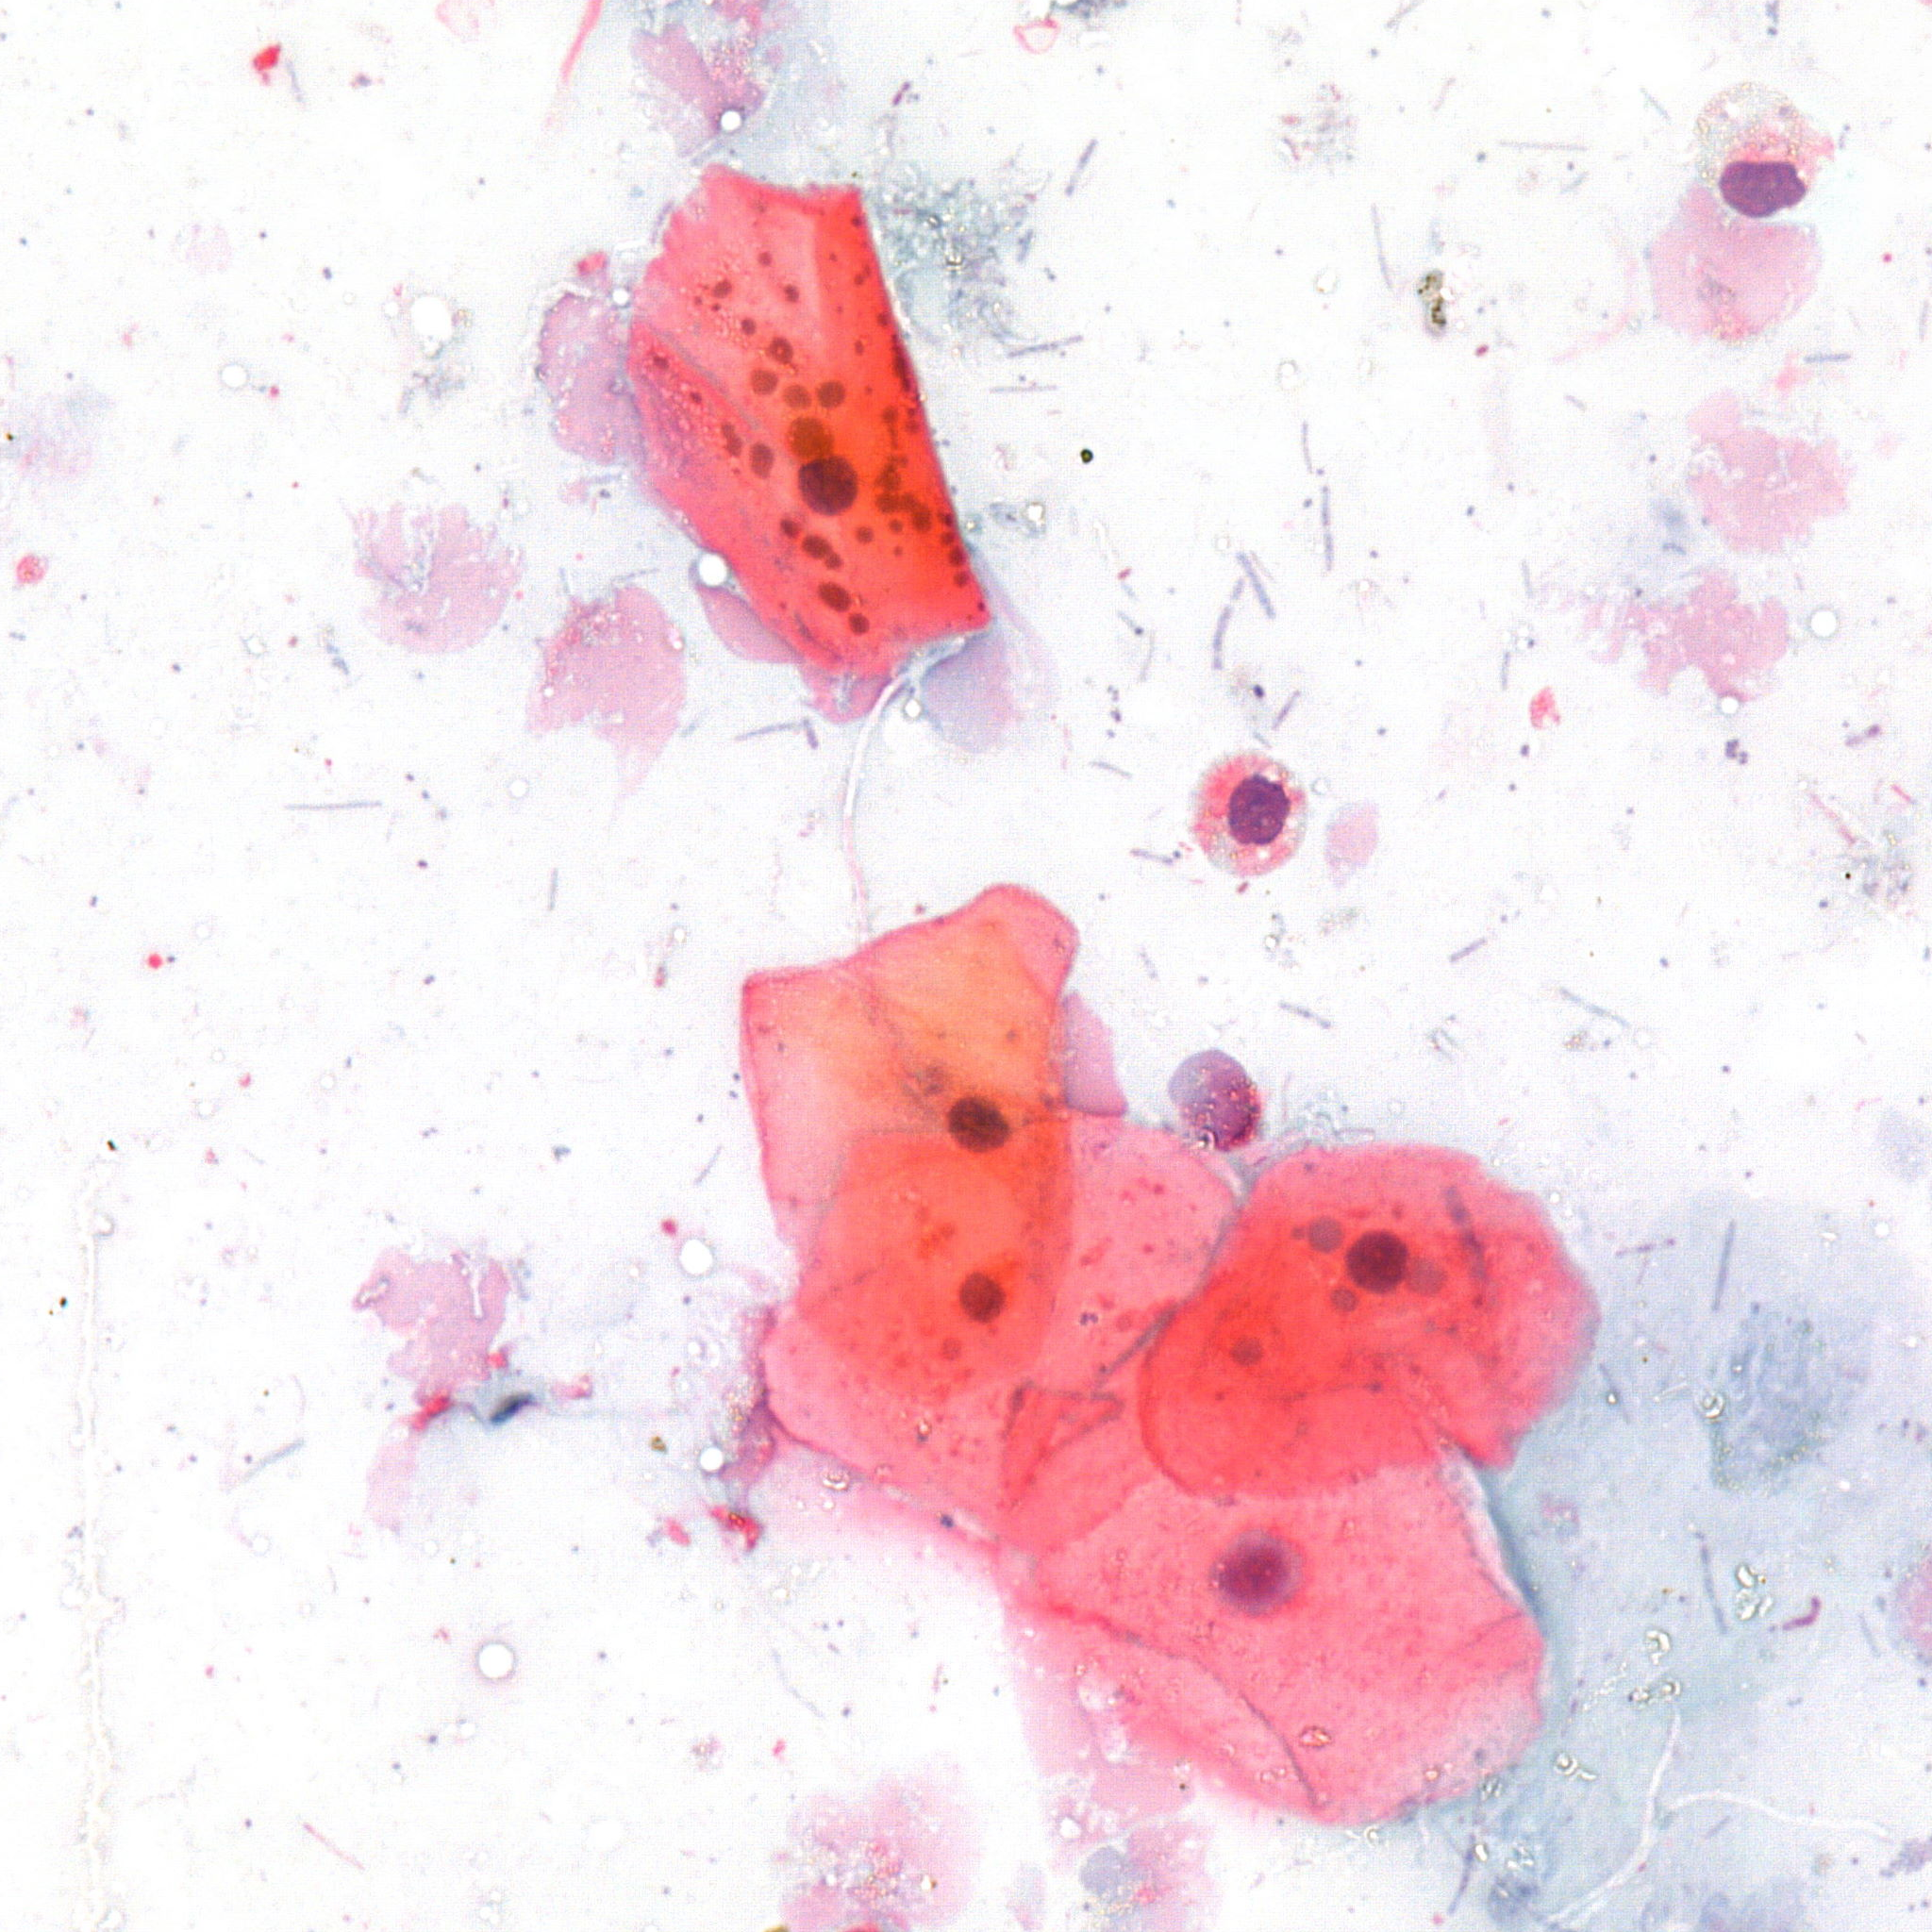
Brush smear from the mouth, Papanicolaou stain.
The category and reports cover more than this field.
Sample category I (scale I to IV): normal or benign squamous epithelial cells, no cytological atypia.
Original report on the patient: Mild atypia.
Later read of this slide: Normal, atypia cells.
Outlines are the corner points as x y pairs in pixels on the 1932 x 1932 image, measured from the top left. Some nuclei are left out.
1. Nucleus: [1722 172 1723 192 1739 210 1770 212 1795 204 1803 194 1803 182 1796 175 1795 169 1790 164 1731 163]
2. Nucleus: [798 470 798 486 801 494 812 509 824 514 835 514 848 508 853 503 857 495 857 475 846 460 833 456 807 462]
3. Nucleus: [946 1113 949 1133 962 1147 971 1151 985 1152 1000 1146 1005 1142 1011 1130 1010 1124 998 1107 991 1100 980 1096 960 1097 951 1105]
4. Nucleus: [1345 1256 1347 1271 1360 1287 1371 1291 1384 1292 1395 1288 1404 1278 1407 1271 1408 1251 1407 1245 1393 1233 1372 1231 1362 1234 1348 1249]
5. Nucleus: [958 1291 958 1301 962 1310 969 1318 976 1322 986 1323 991 1320 999 1313 1005 1301 1006 1294 999 1283 984 1273 975 1272 967 1275 961 1282]
6. Nucleus: [1210 1572 1211 1581 1224 1604 1248 1614 1264 1614 1285 1604 1294 1594 1300 1582 1301 1558 1295 1550 1280 1538 1263 1530 1247 1531 1239 1535 1224 1549 1217 1557]